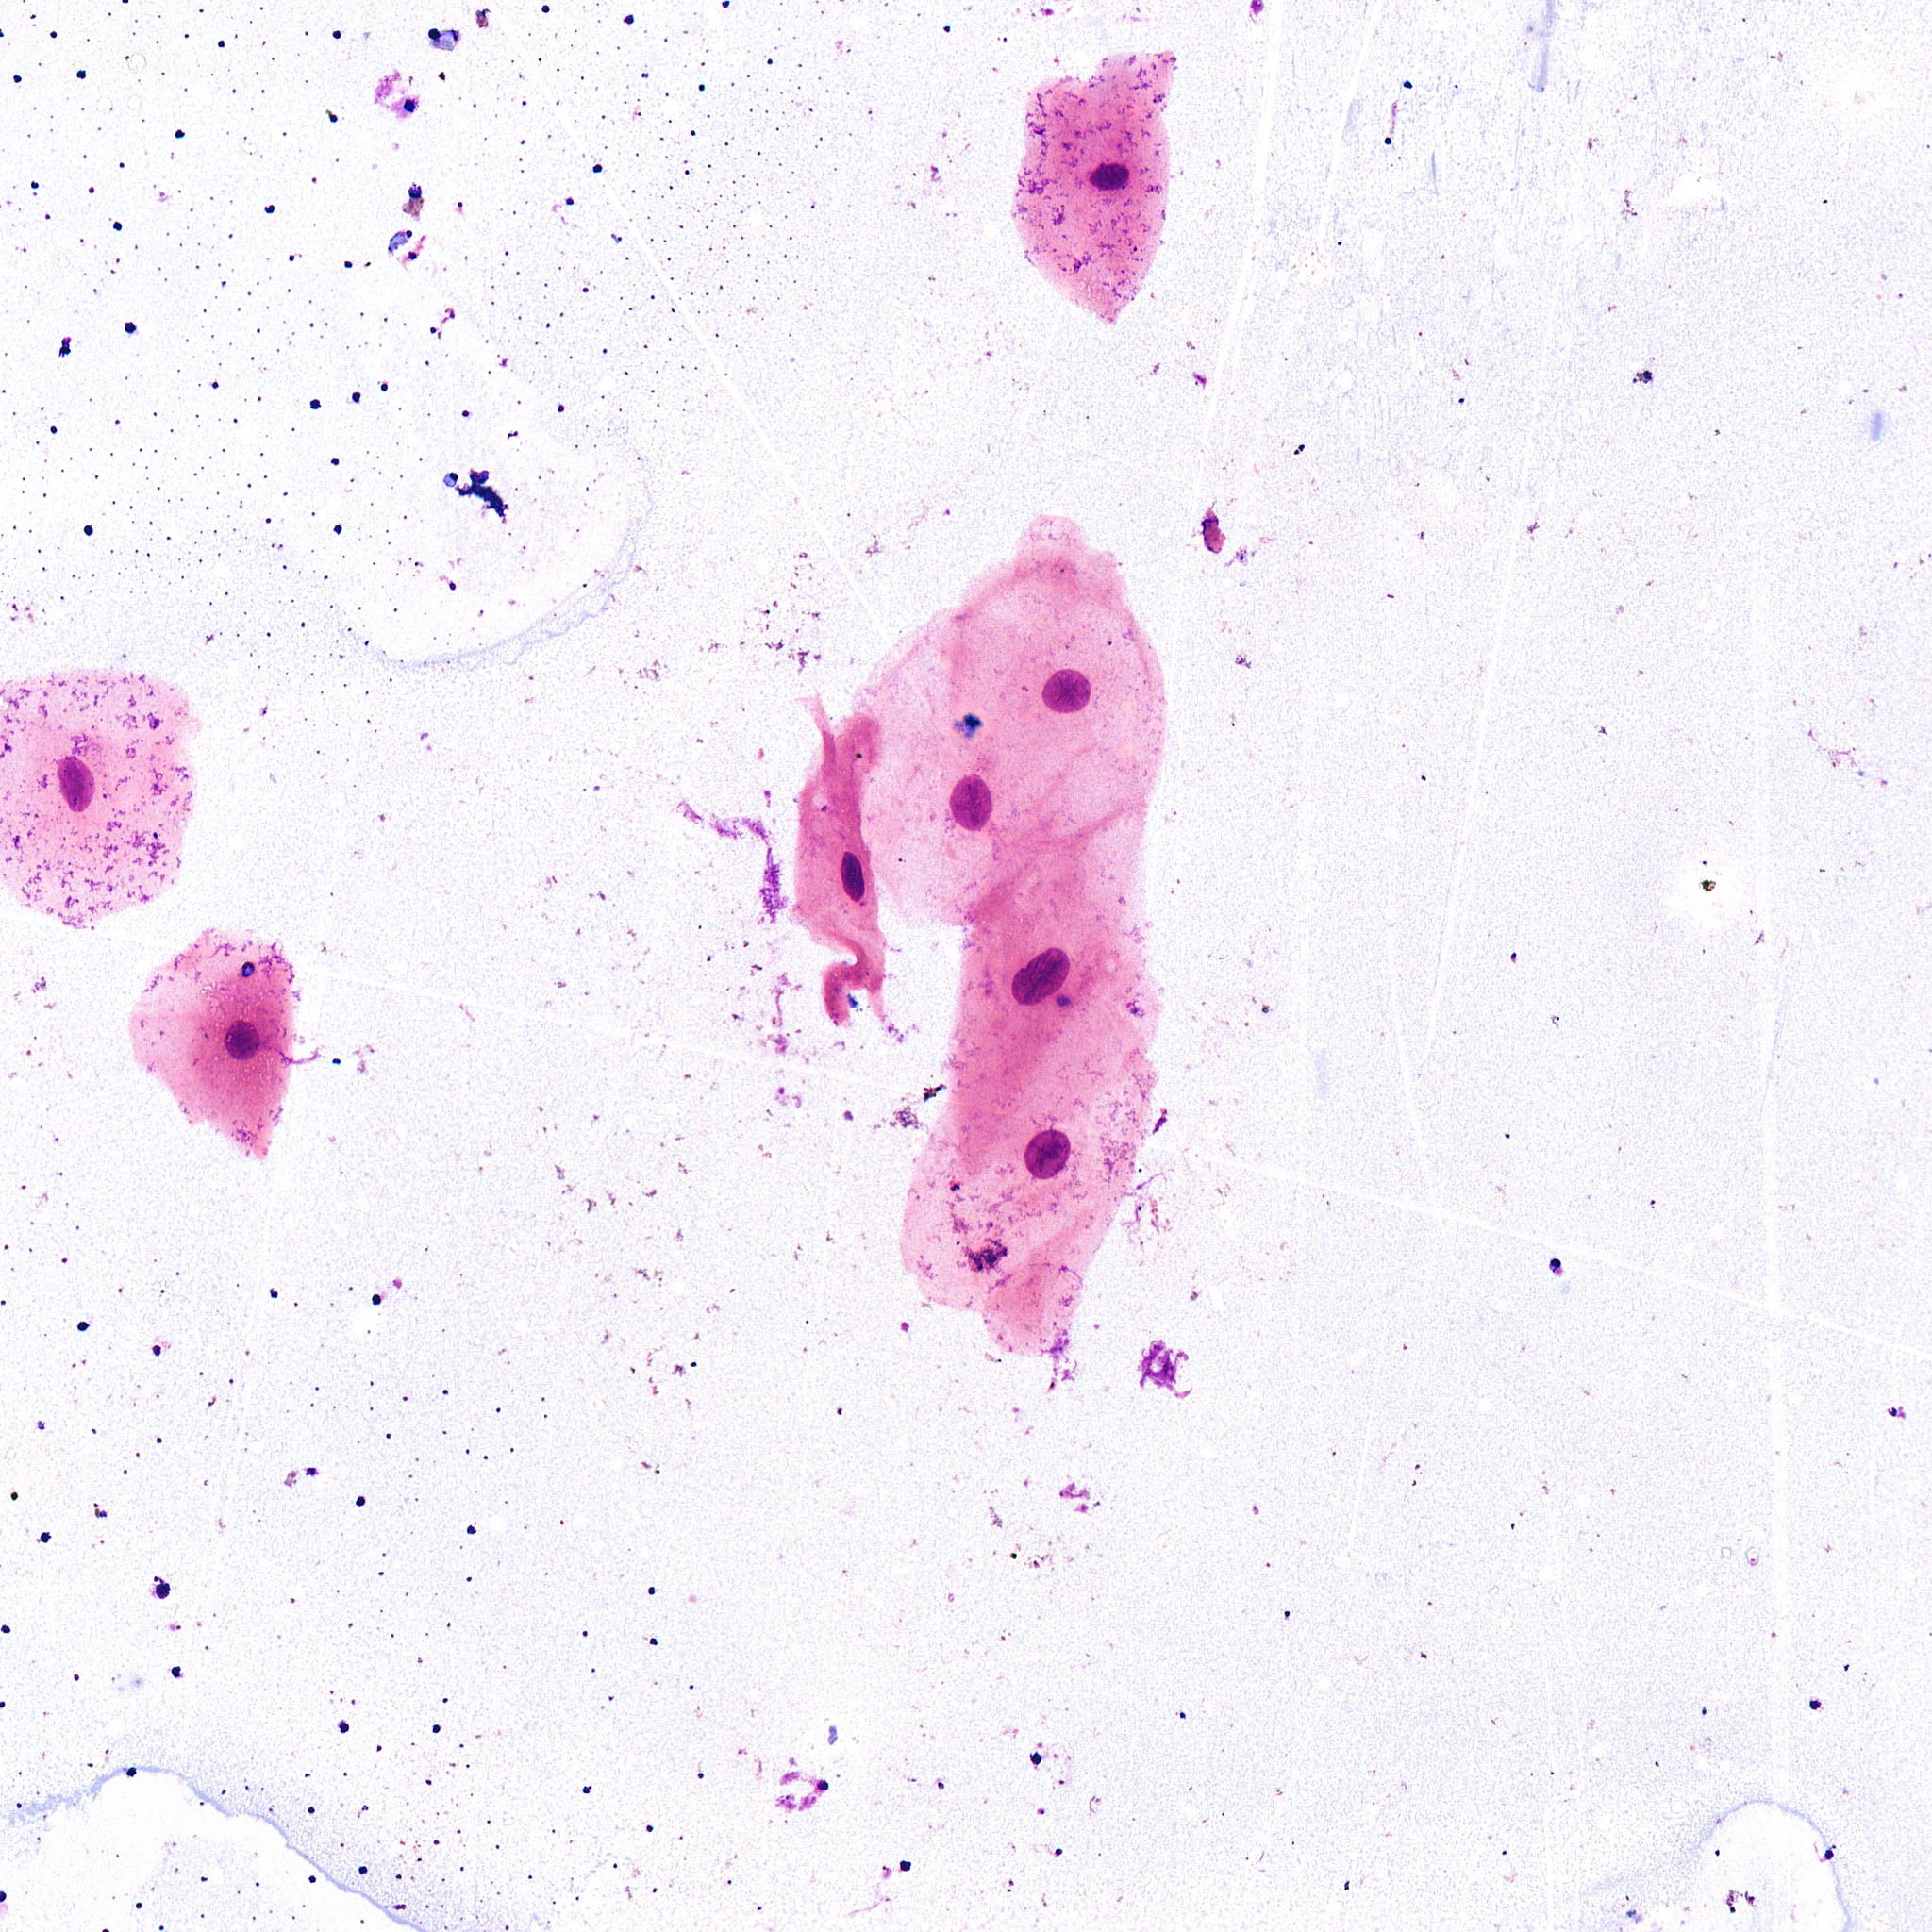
Cells brushed from the oral mucosa, MGG stain.
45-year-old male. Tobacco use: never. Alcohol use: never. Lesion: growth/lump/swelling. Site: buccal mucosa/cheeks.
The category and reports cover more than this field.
Sample category I (scale I to IV): normal or benign squamous epithelial cells, no cytological atypia.
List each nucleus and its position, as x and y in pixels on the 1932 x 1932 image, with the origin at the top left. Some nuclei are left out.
Nuclei: x=1109, y=177; x=1068, y=691; x=76, y=785; x=970, y=803; x=852, y=876; x=1041, y=976; x=242, y=1040; x=1048, y=1155
Original report on the patient: Normal.
Later read of this slide: Normal.